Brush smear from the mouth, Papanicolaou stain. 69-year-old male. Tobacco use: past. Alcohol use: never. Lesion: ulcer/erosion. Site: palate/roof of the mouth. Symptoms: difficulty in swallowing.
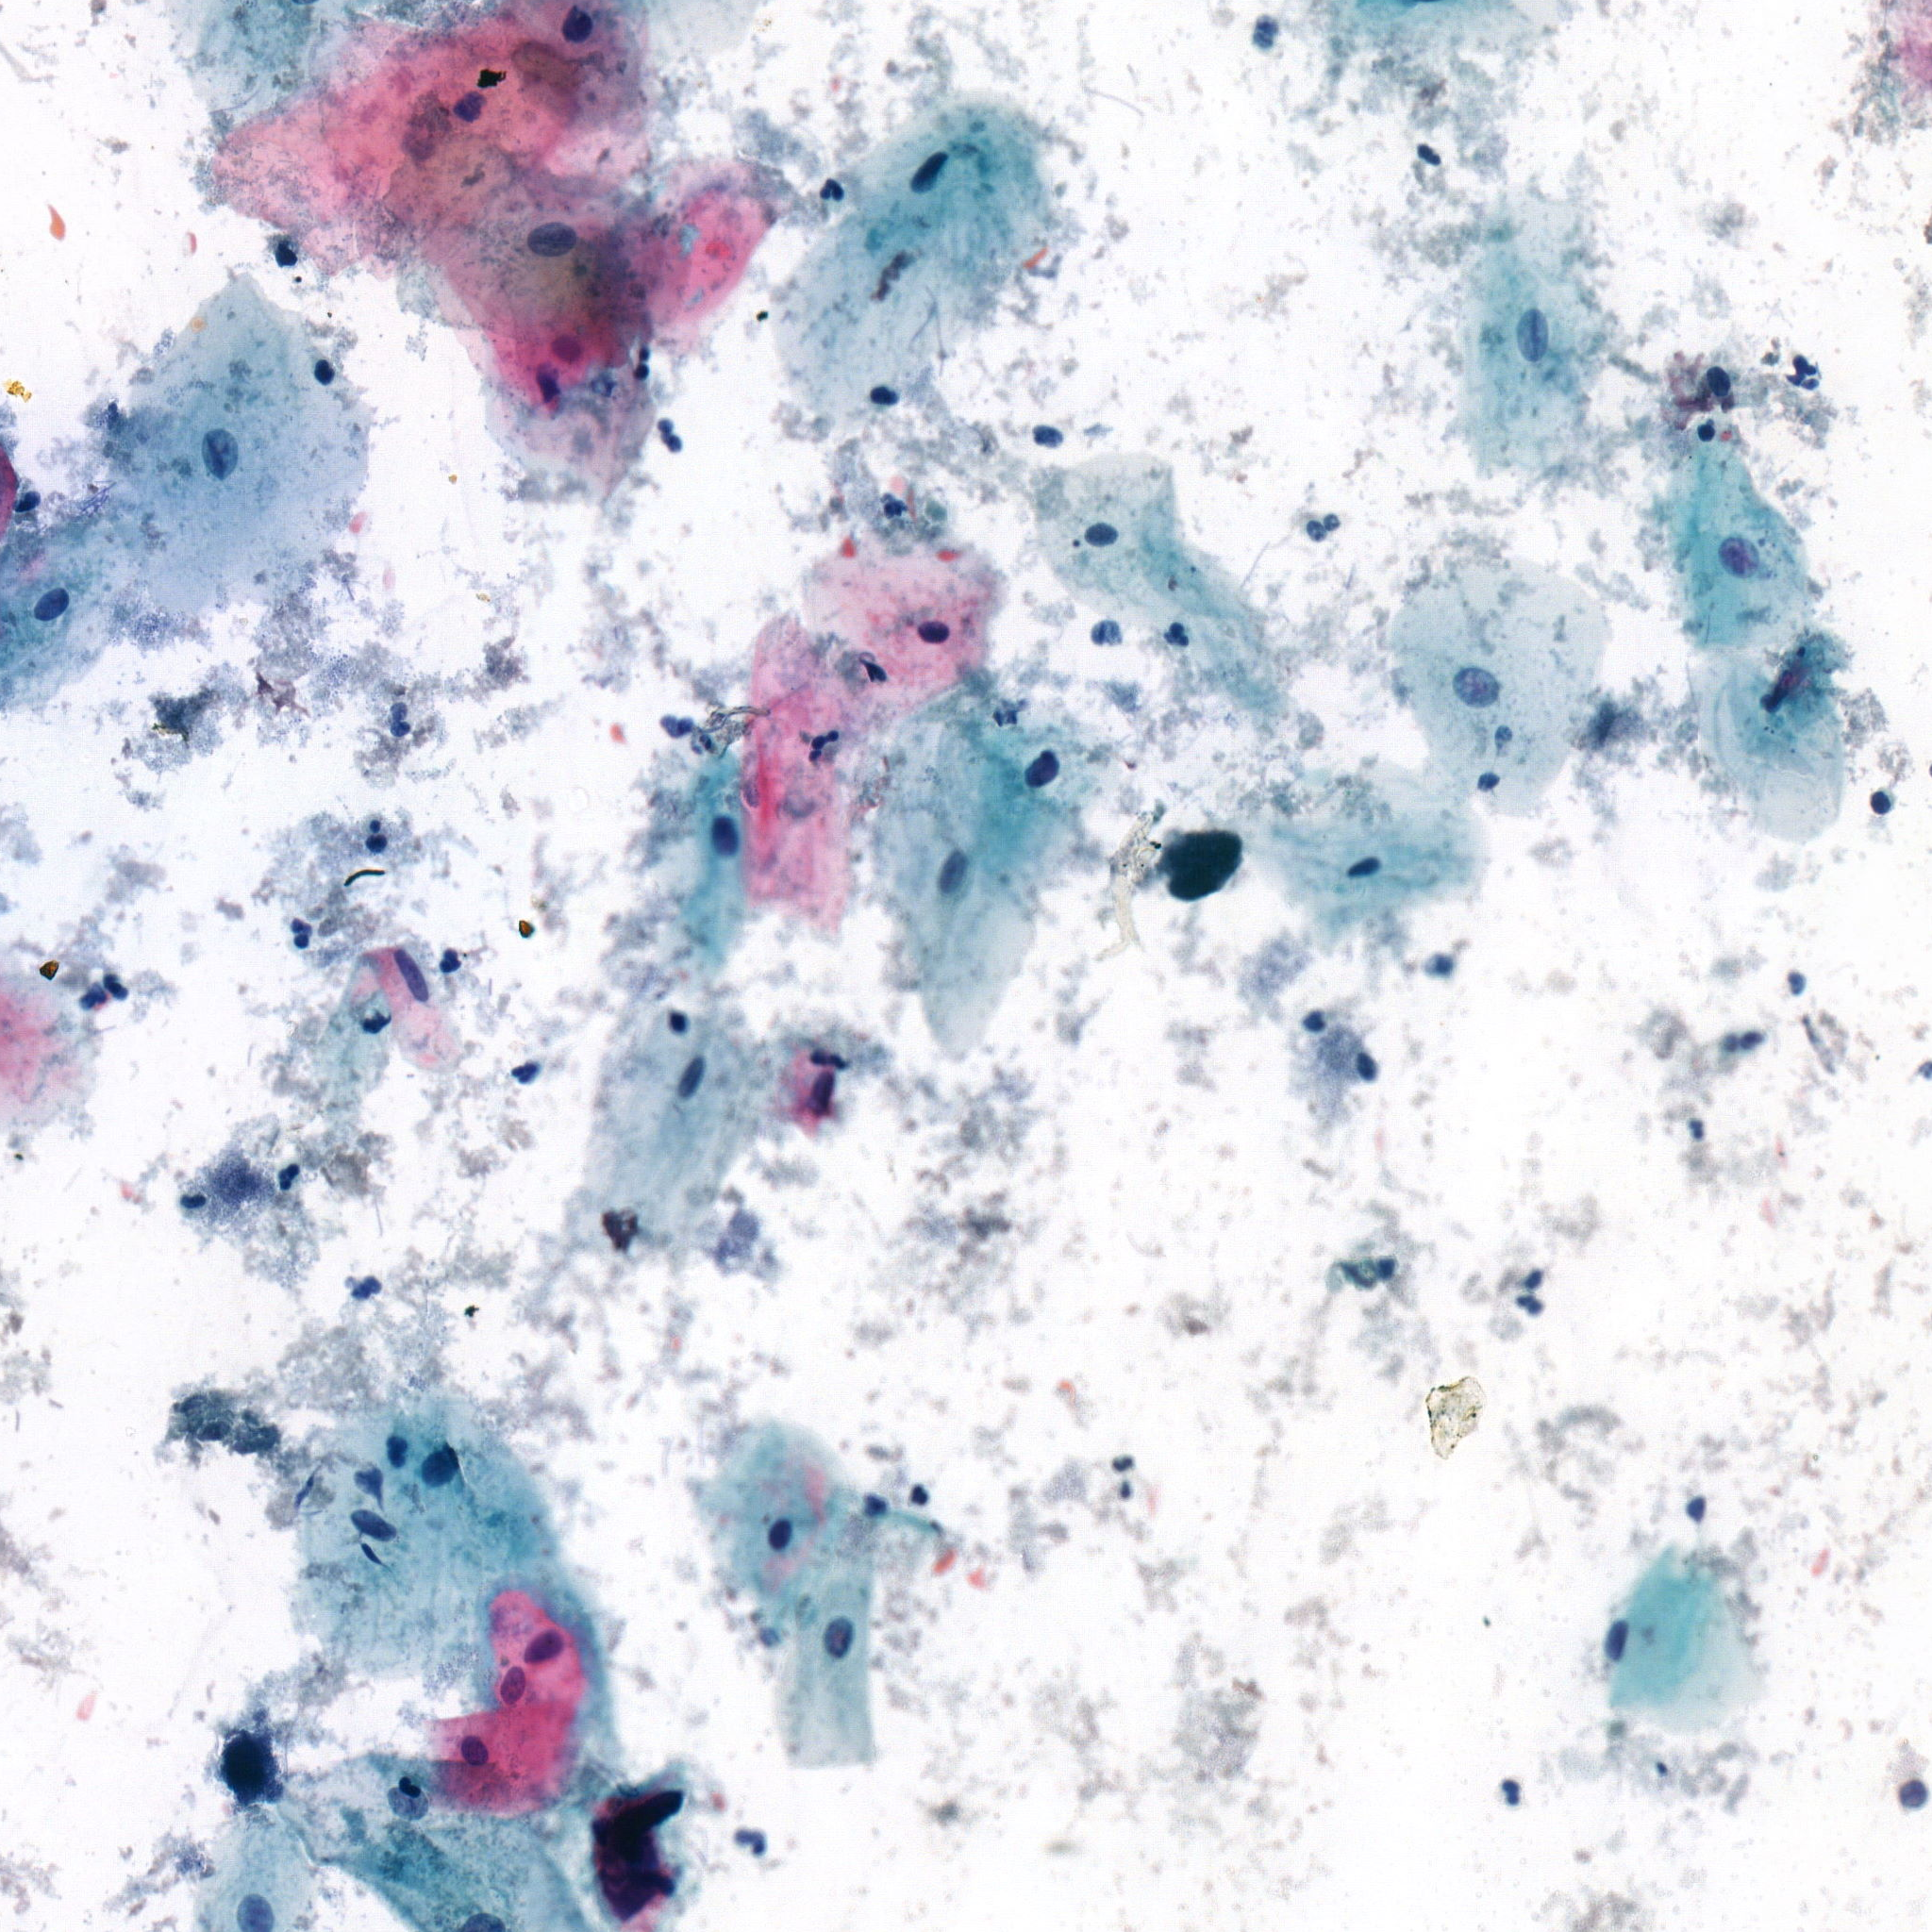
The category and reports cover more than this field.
The sample was graded category II or III on a scale from I to IV: mild changes up to atypical or suspicious cells, not definitely malignant.
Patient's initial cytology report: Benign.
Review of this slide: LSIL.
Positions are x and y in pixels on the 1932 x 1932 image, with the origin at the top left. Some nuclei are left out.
Nuclei: x=577, y=24; x=468, y=106; x=928, y=171; x=551, y=239; x=1531, y=335; x=566, y=349; x=883, y=395; x=219, y=454; x=1100, y=534; x=1738, y=556; x=51, y=603; x=932, y=631; x=1475, y=686; x=1041, y=768; x=724, y=835; x=1364, y=867; x=952, y=872; x=411, y=975; x=1366, y=1066; x=690, y=1076; x=439, y=1465; x=374, y=1524; x=779, y=1533; x=838, y=1637; x=1616, y=1640; x=543, y=1646; x=512, y=1685; x=474, y=1749; x=408, y=1804; x=255, y=1912; x=483, y=1922